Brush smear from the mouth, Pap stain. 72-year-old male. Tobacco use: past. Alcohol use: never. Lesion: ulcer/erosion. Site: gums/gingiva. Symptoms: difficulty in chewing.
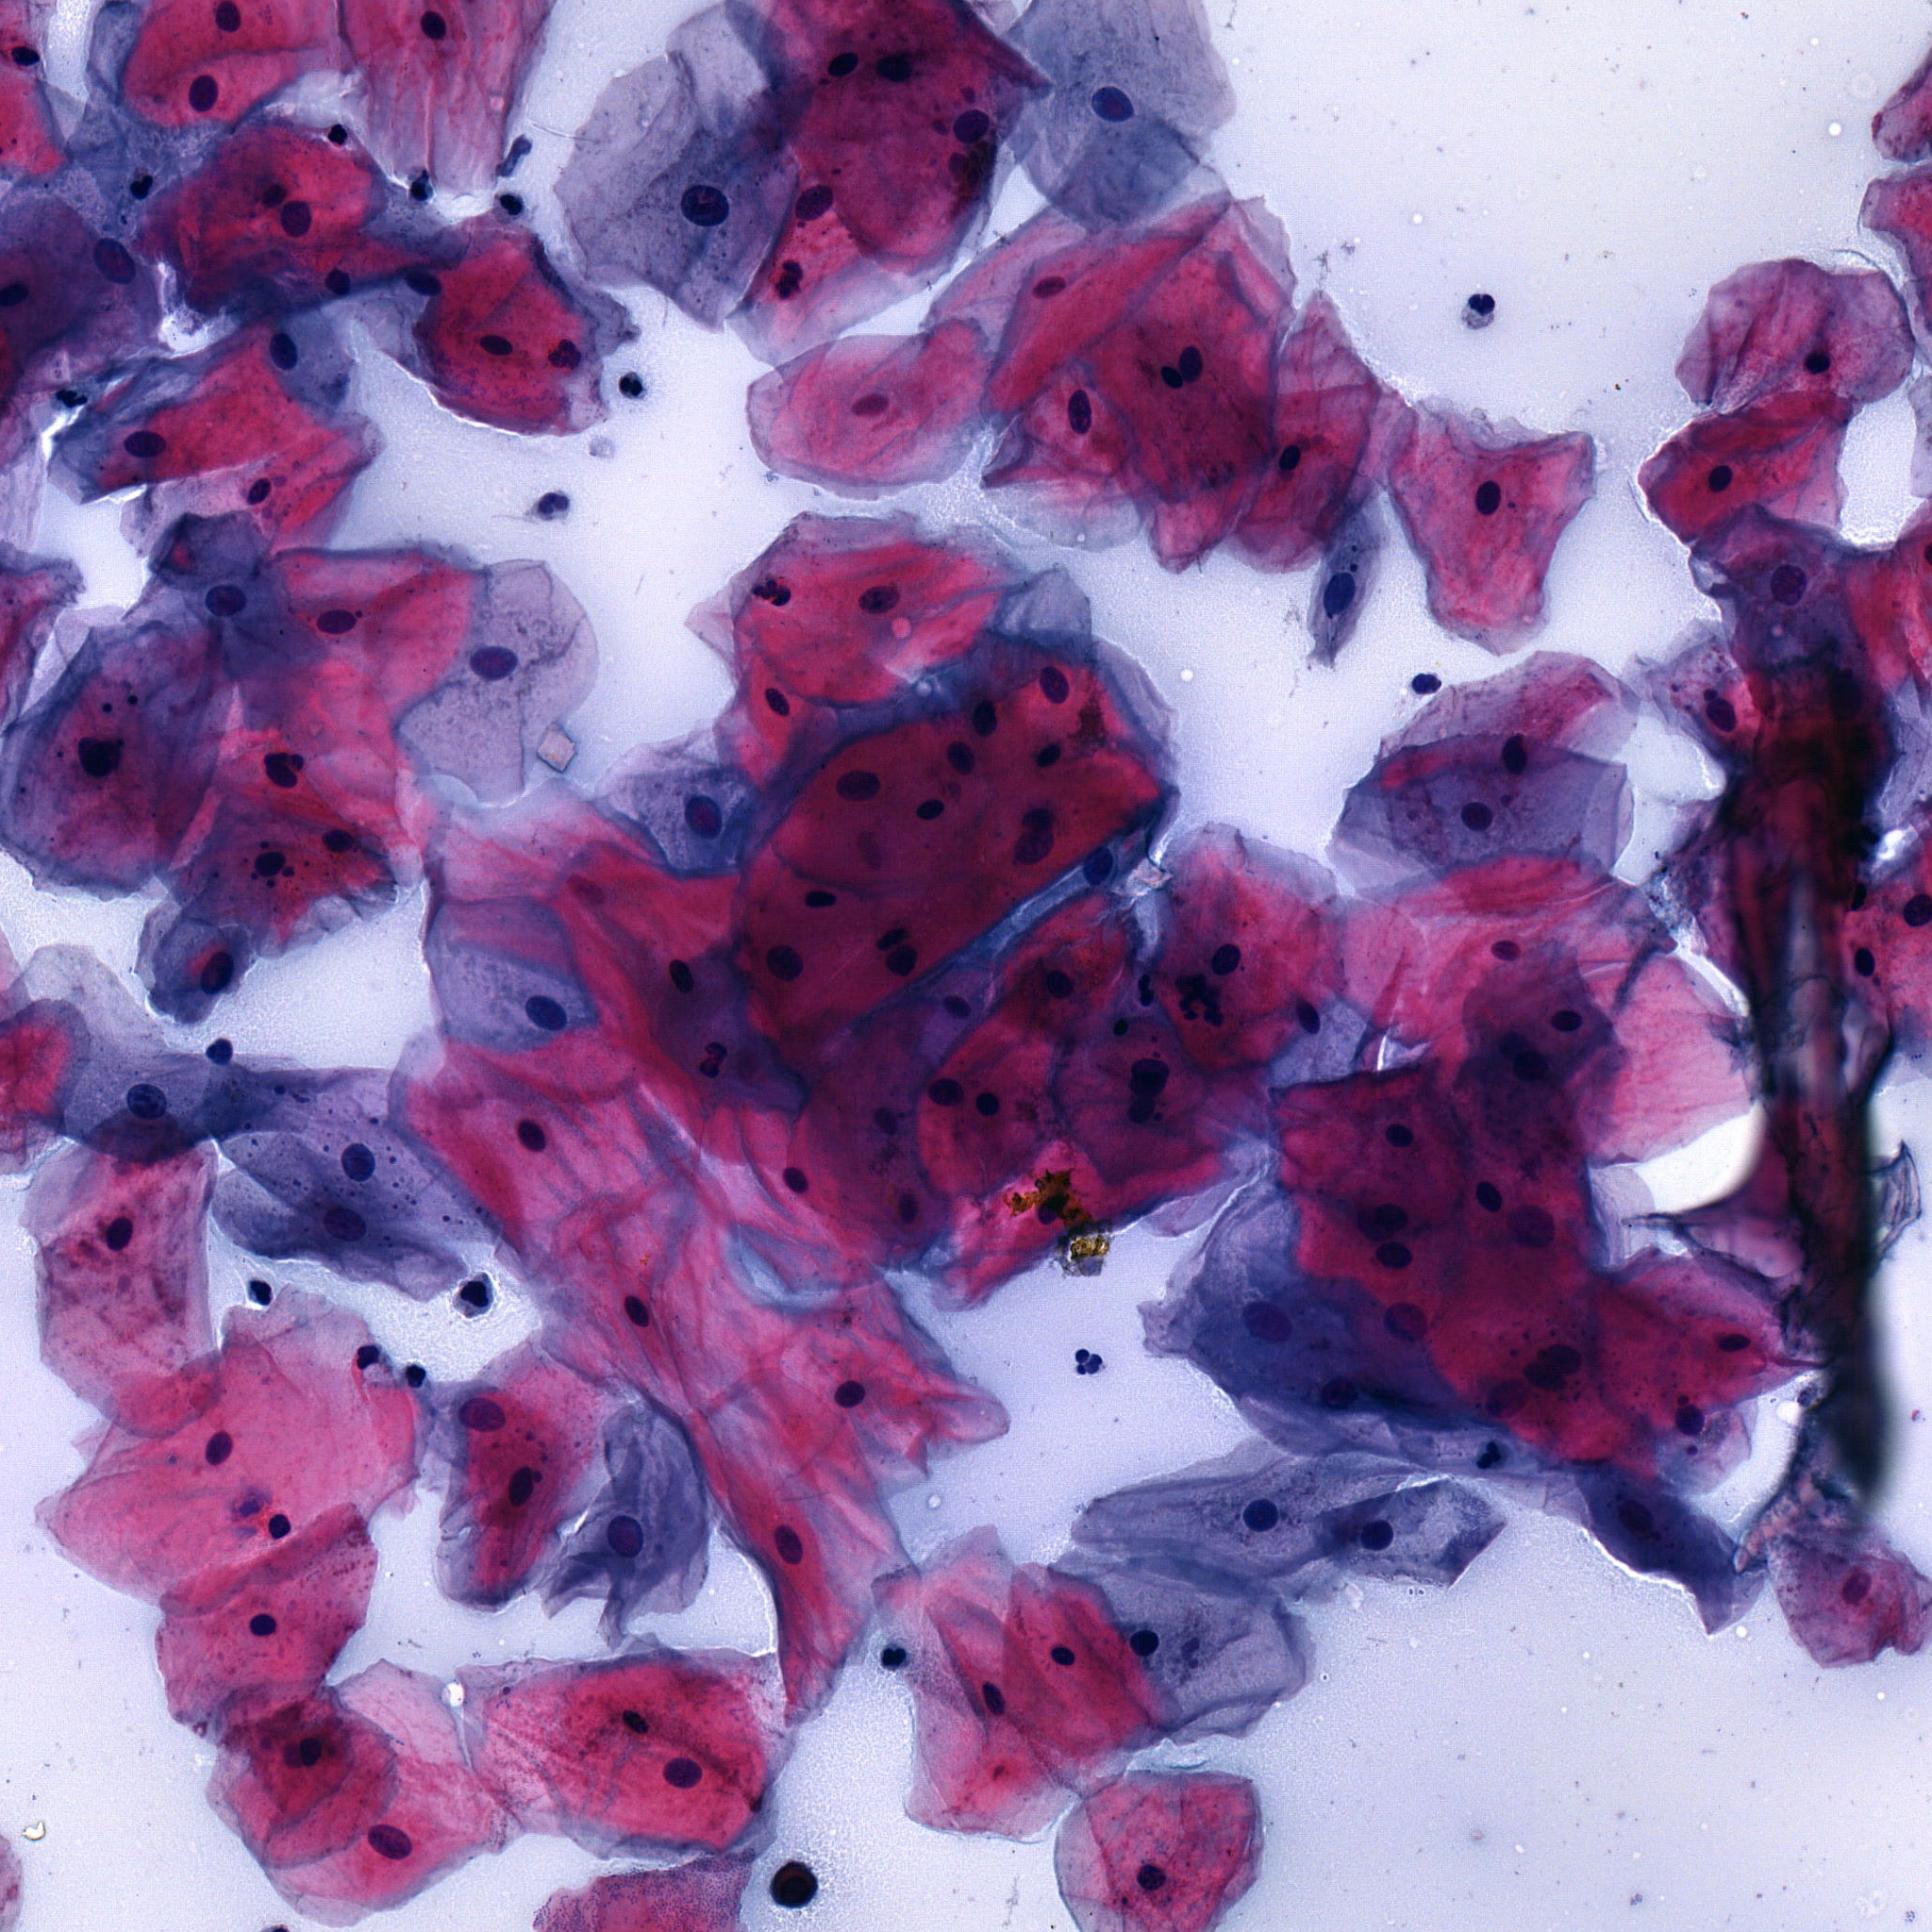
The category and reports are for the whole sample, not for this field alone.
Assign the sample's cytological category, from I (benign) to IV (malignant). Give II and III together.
Category I: normal or benign squamous epithelial cells, no cytological atypia.
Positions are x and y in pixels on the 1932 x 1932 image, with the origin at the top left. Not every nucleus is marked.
Nuclei: x=228, y=17; x=433, y=25; x=26, y=57; x=842, y=65; x=894, y=67; x=203, y=93; x=1112, y=104; x=972, y=126; x=813, y=203; x=705, y=205; x=296, y=219; x=114, y=260; x=425, y=284; x=1049, y=287; x=15, y=294; x=495, y=345; x=284, y=351; x=1817, y=363; x=1191, y=365; x=1172, y=377; x=870, y=405; x=1080, y=412; x=144, y=444; x=1290, y=458; x=1720, y=478; x=1488, y=498; x=1788, y=584; x=1339, y=594; x=878, y=599; x=225, y=600; x=336, y=624; x=493, y=663; x=1054, y=684; x=777, y=701; x=1721, y=713; x=984, y=718; x=1514, y=755; x=960, y=758; x=858, y=785; x=930, y=810; x=1477, y=816; x=703, y=817; x=1038, y=820; x=339, y=841; x=1033, y=848; x=269, y=865; x=1098, y=867; x=587, y=891; x=1916, y=910; x=1505, y=950; x=1225, y=959; x=901, y=959; x=1864, y=962; x=784, y=963; x=217, y=974; x=682, y=976; x=1059, y=984; x=957, y=1006; x=545, y=1013; x=1307, y=1016; x=1566, y=1021; x=1529, y=1064; x=1149, y=1080; x=945, y=1092; x=147, y=1101; x=987, y=1104; x=886, y=1122; x=1399, y=1135; x=532, y=1136; x=358, y=1162; x=795, y=1180; x=1488, y=1196; x=908, y=1207; x=1391, y=1217; x=344, y=1223; x=1531, y=1227; x=118, y=1234; x=1394, y=1255; x=637, y=1311; x=1267, y=1322; x=1405, y=1323; x=1735, y=1344; x=1560, y=1360; x=1544, y=1378; x=850, y=1394; x=1340, y=1394; x=482, y=1413; x=1690, y=1419; x=219, y=1448; x=524, y=1486; x=1261, y=1515; x=1636, y=1518; x=279, y=1527; x=1376, y=1535; x=625, y=1536; x=788, y=1544; x=1857, y=1587; x=262, y=1625; x=1144, y=1644; x=1063, y=1656; x=993, y=1698; x=635, y=1722; x=310, y=1752; x=682, y=1773; x=390, y=1842; x=1151, y=1877
Patient's initial cytology report: Normal.
Review of this slide: NILM.